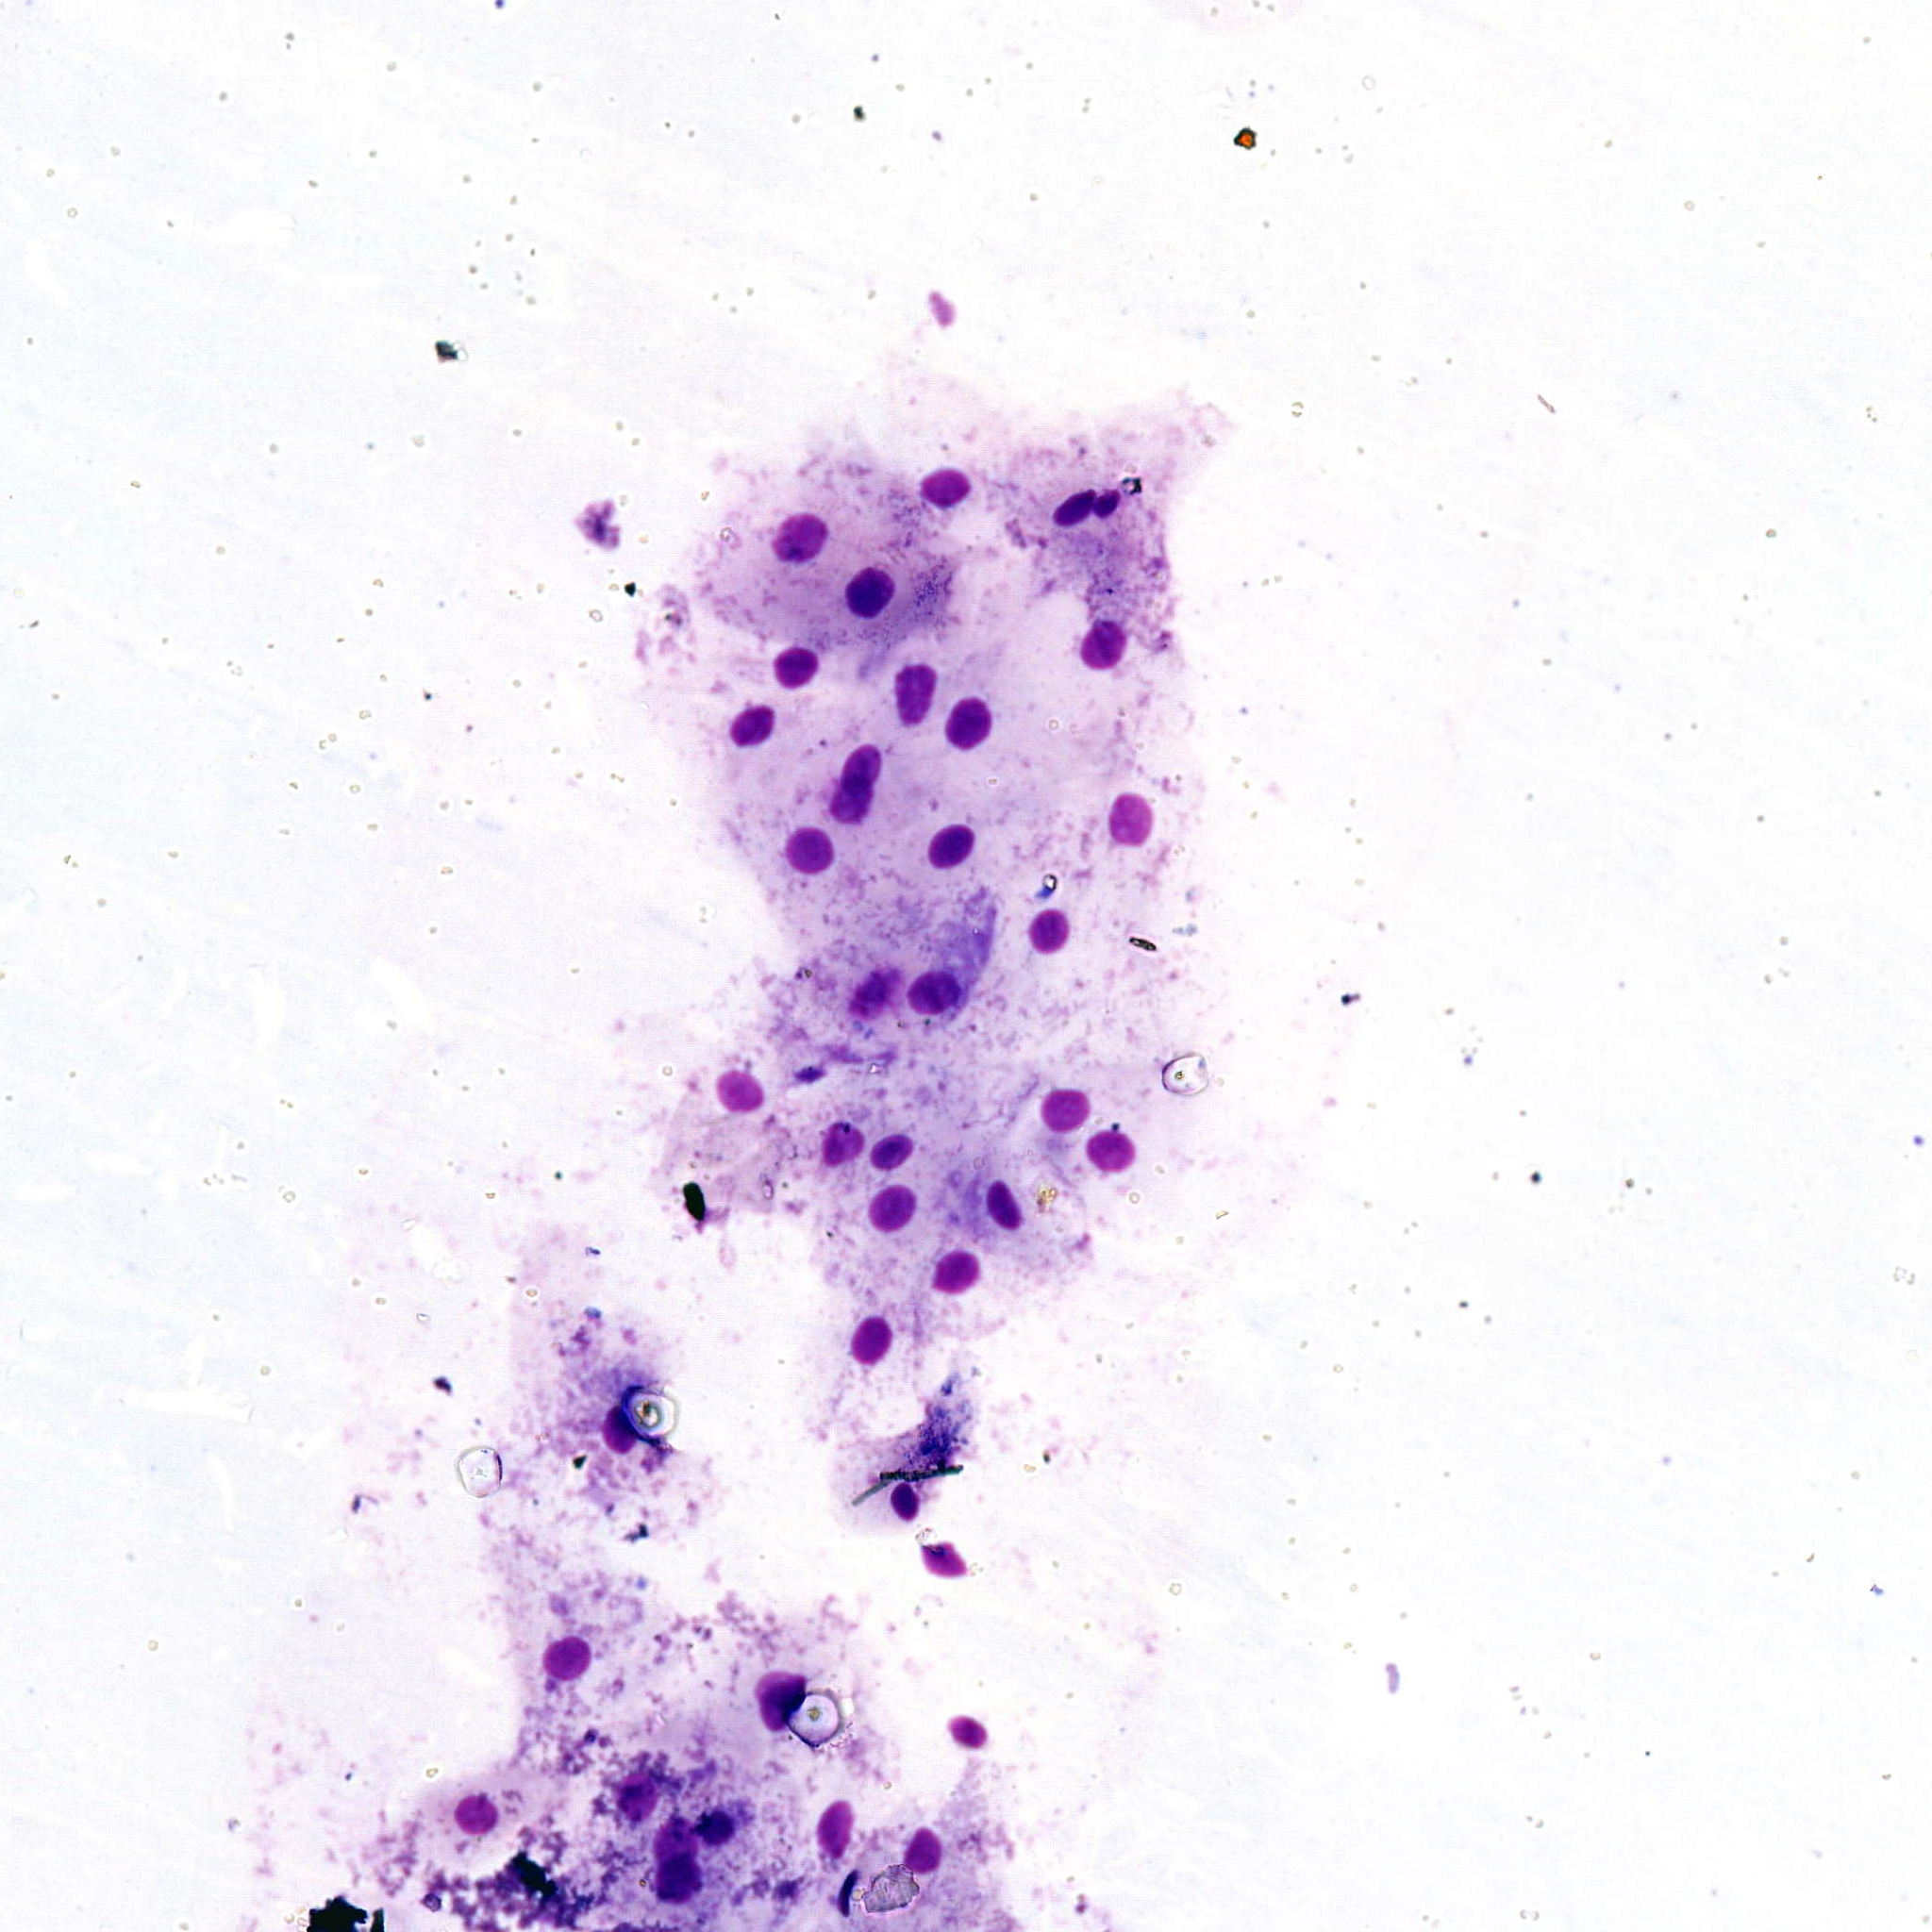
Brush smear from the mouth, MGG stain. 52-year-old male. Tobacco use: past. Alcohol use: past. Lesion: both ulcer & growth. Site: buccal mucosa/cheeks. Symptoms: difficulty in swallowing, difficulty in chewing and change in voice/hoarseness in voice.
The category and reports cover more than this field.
Cytological category of the sample: I of IV, normal or benign squamous epithelial cells, no cytological atypia.
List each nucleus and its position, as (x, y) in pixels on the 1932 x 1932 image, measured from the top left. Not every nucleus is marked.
Nuclei: (944, 487); (1072, 509); (799, 538); (870, 593); (1104, 645); (796, 667); (915, 694); (968, 723); (751, 726); (861, 765); (853, 796); (1131, 819); (950, 846); (808, 850); (1048, 931); (934, 992); (739, 1091); (1065, 1111); (842, 1143); (1110, 1149); (891, 1152); (1004, 1205); (892, 1207); (956, 1272); (871, 1340); (906, 1501); (566, 1658); (637, 1798); (475, 1813); (834, 1830); (924, 1851); (679, 1877)
Original report on the patient: Normal.
Later read of this slide: Normal.